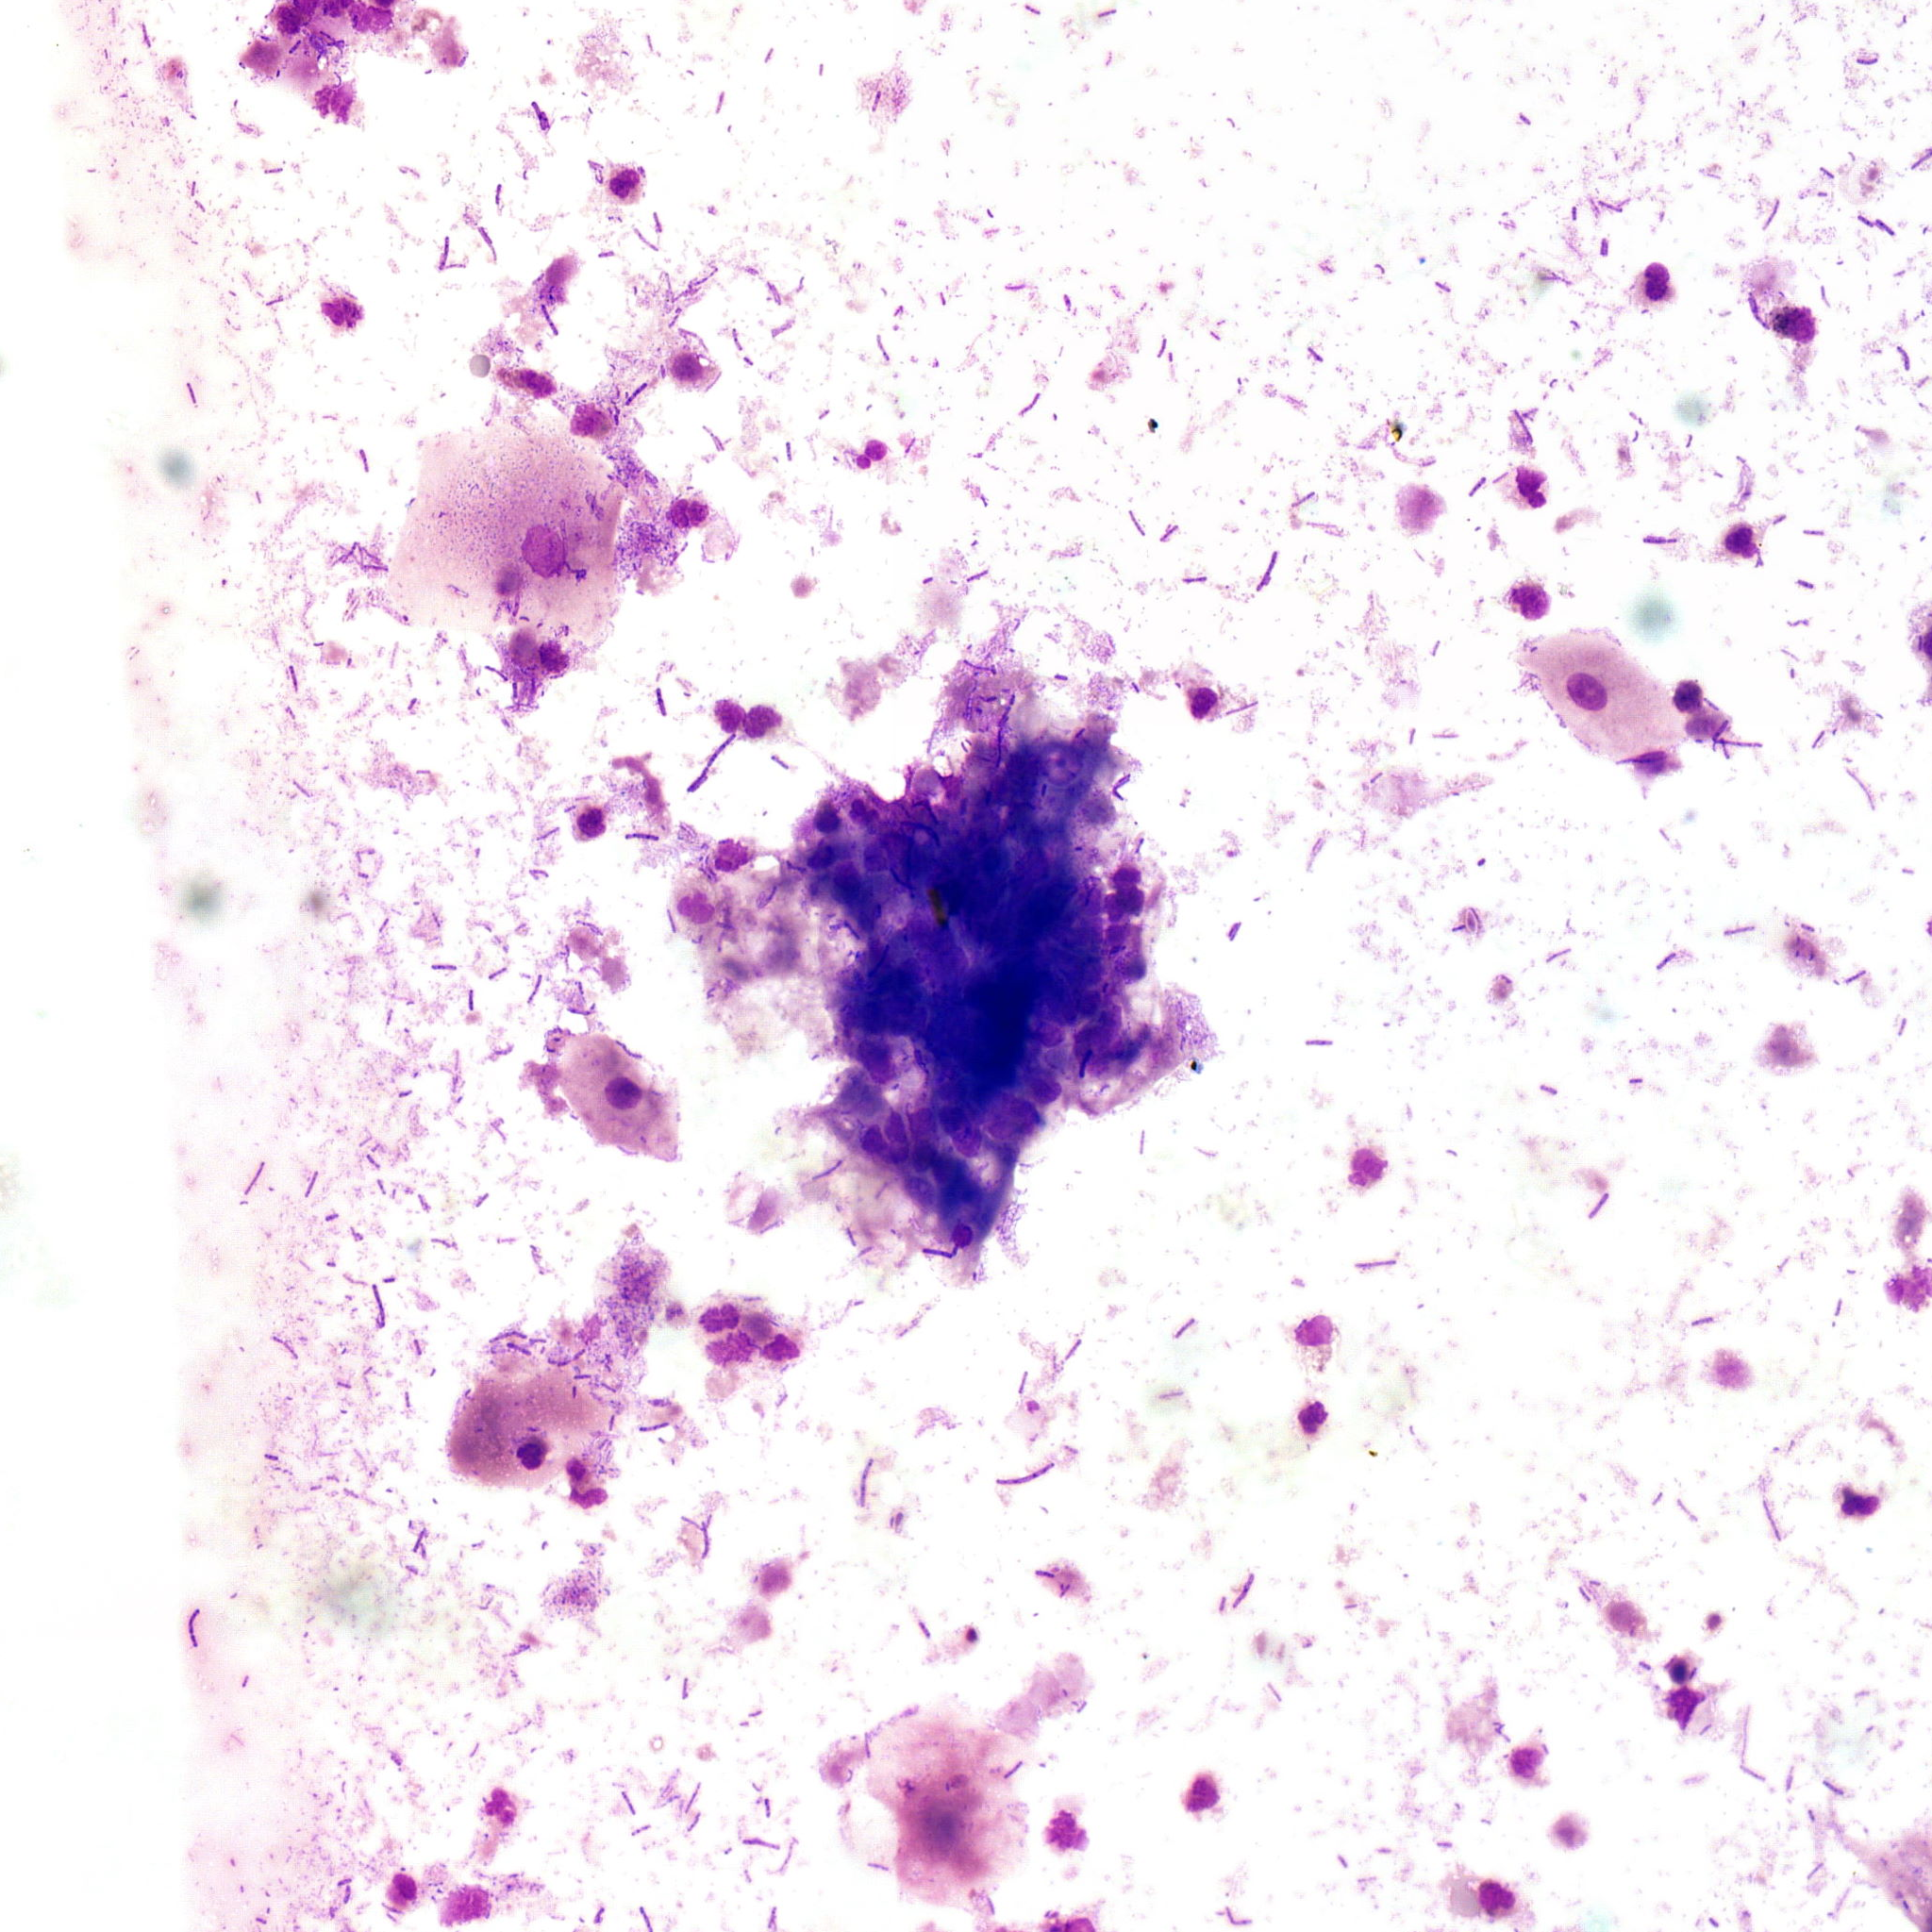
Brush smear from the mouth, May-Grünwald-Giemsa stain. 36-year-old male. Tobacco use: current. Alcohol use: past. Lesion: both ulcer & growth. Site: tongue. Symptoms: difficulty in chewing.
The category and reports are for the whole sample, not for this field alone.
Cytological category of the sample: II or III of IV, mild changes up to atypical or suspicious cells, not definitely malignant.
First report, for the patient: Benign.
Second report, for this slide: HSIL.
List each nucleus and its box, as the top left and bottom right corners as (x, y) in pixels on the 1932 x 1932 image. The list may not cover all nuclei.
Nuclei: (522, 524), (565, 577); (1566, 672), (1607, 710); (604, 1075), (643, 1109); (954, 1224), (972, 1247); (516, 1437), (548, 1470)